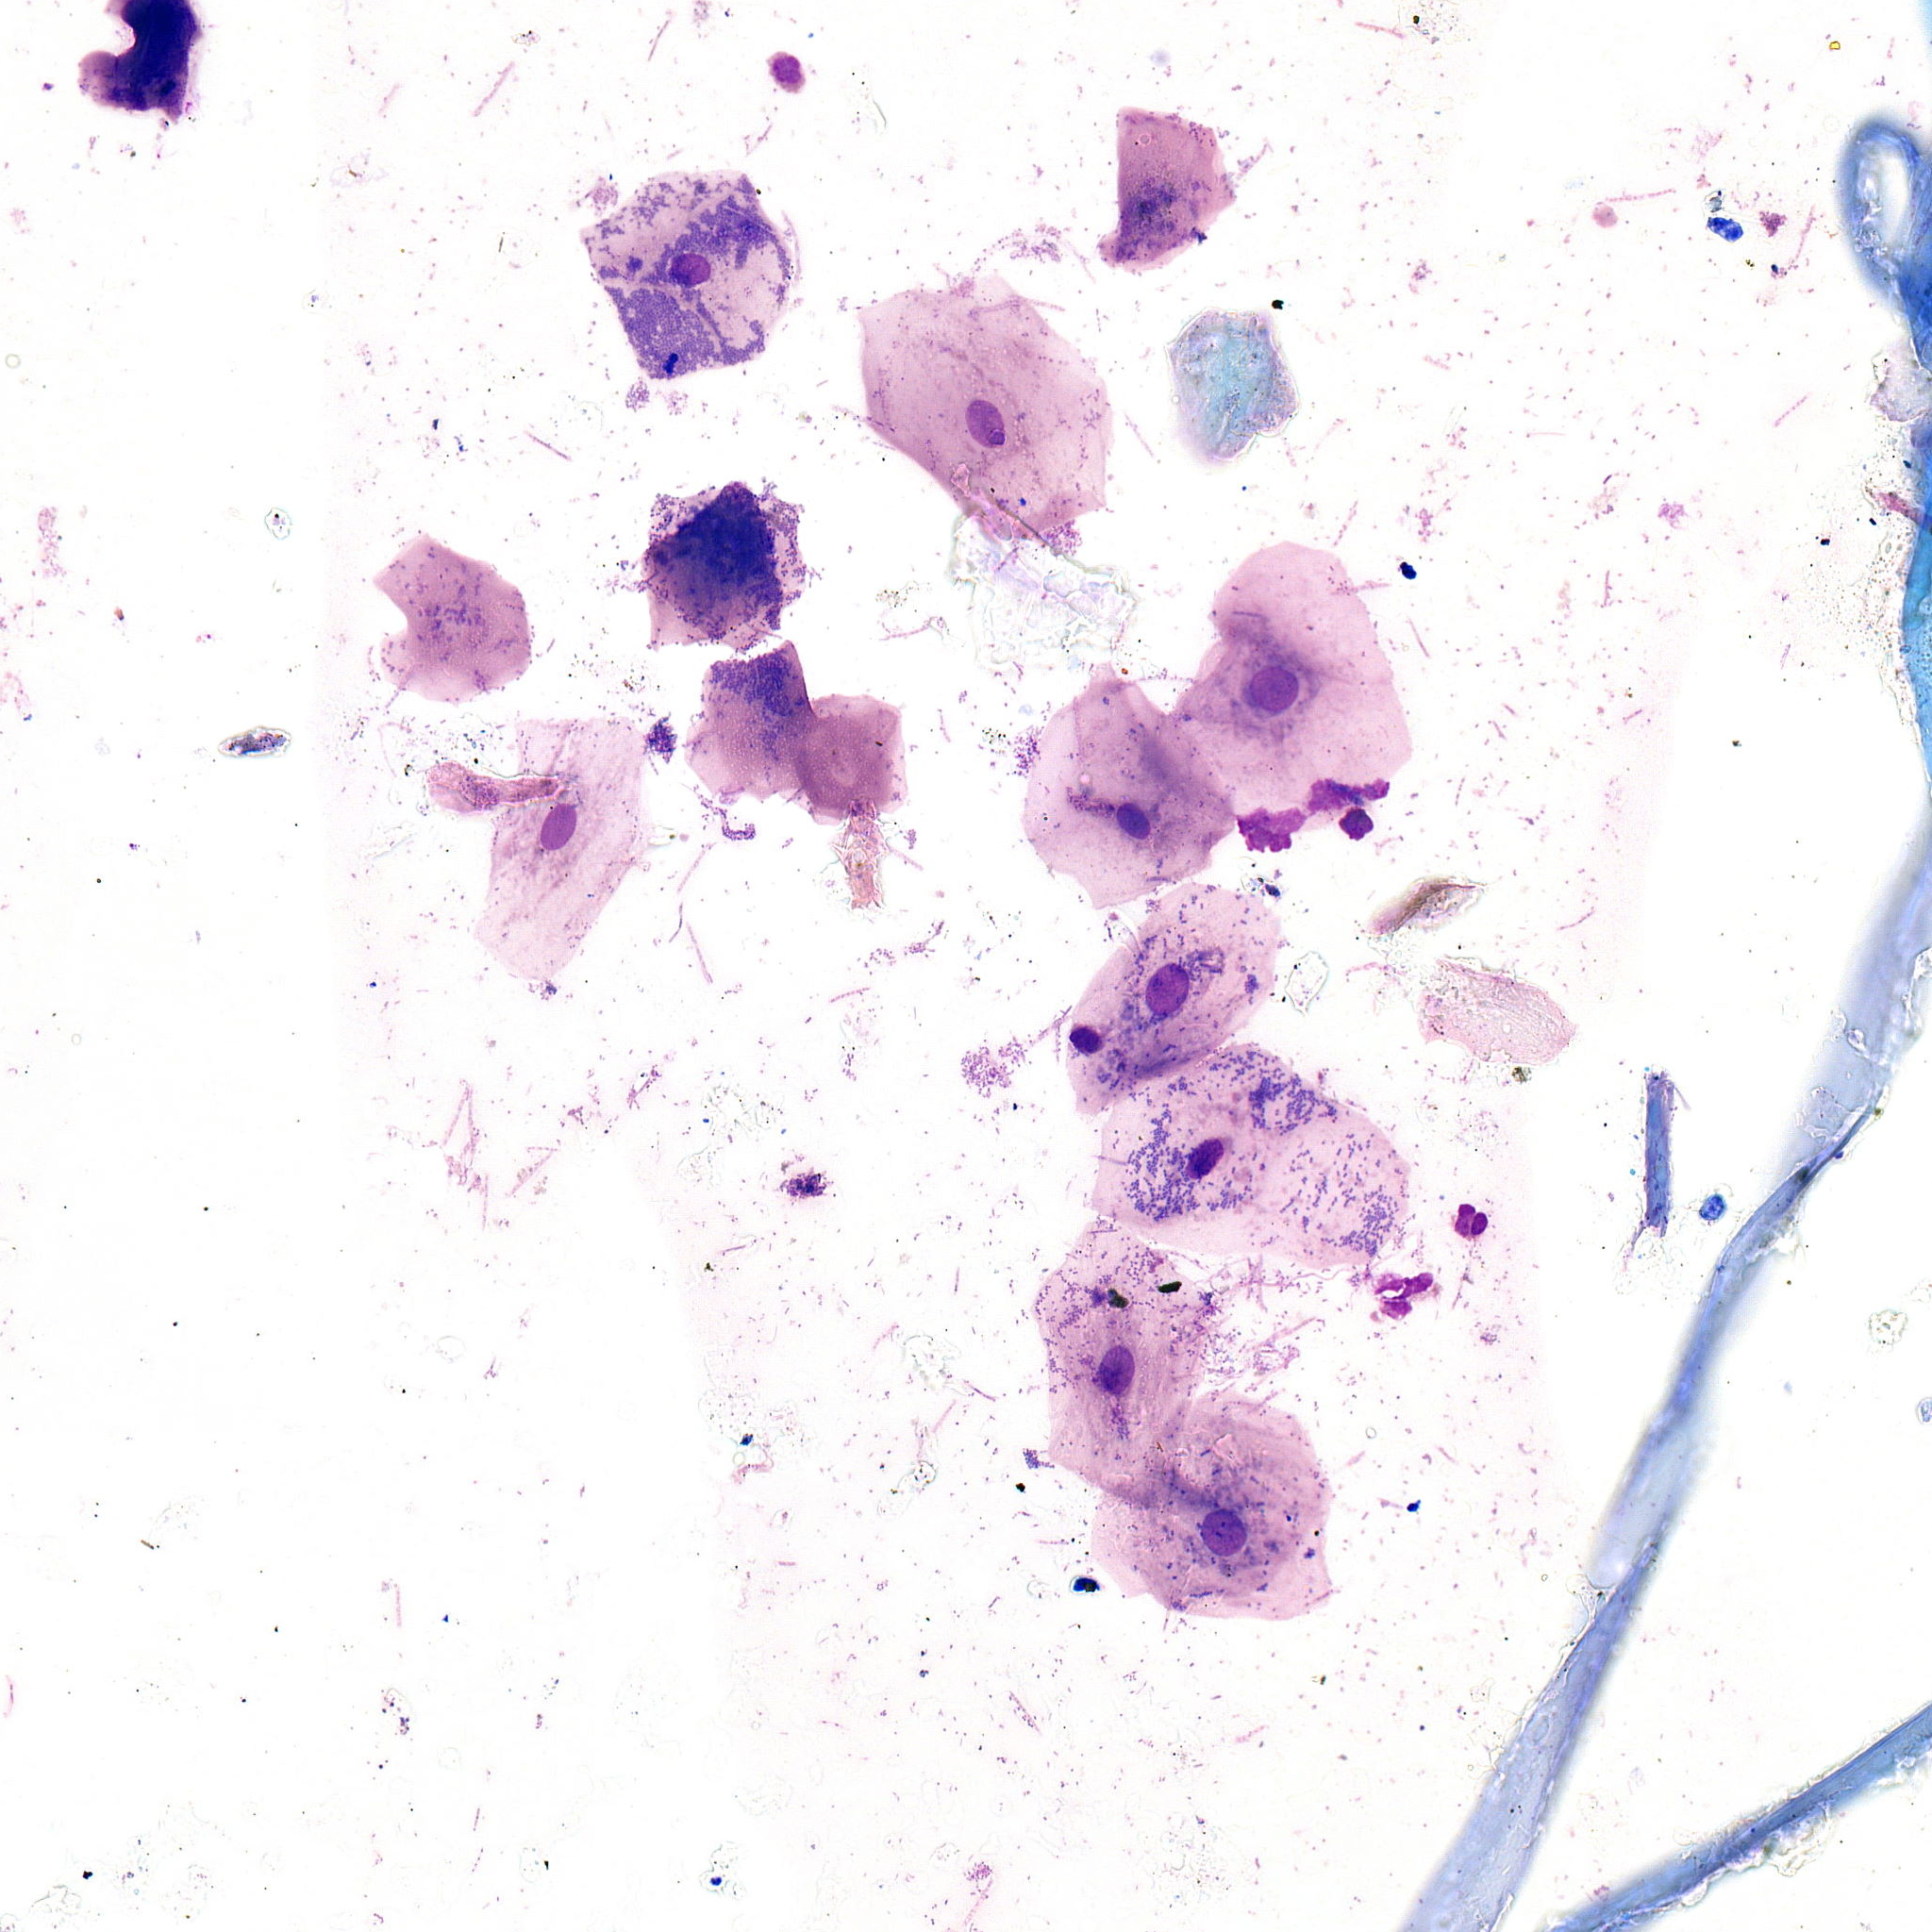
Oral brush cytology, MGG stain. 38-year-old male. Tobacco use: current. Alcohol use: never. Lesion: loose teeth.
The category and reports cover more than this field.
Sample category I (scale I to IV): normal or benign squamous epithelial cells, no cytological atypia.
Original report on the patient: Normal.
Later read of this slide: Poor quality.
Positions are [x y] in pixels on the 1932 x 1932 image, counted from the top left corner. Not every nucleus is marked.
Nuclei: [690 269]; [985 423]; [1274 691]; [1133 820]; [558 826]; [1167 991]; [1205 1159]; [1114 1370]; [1222 1532]